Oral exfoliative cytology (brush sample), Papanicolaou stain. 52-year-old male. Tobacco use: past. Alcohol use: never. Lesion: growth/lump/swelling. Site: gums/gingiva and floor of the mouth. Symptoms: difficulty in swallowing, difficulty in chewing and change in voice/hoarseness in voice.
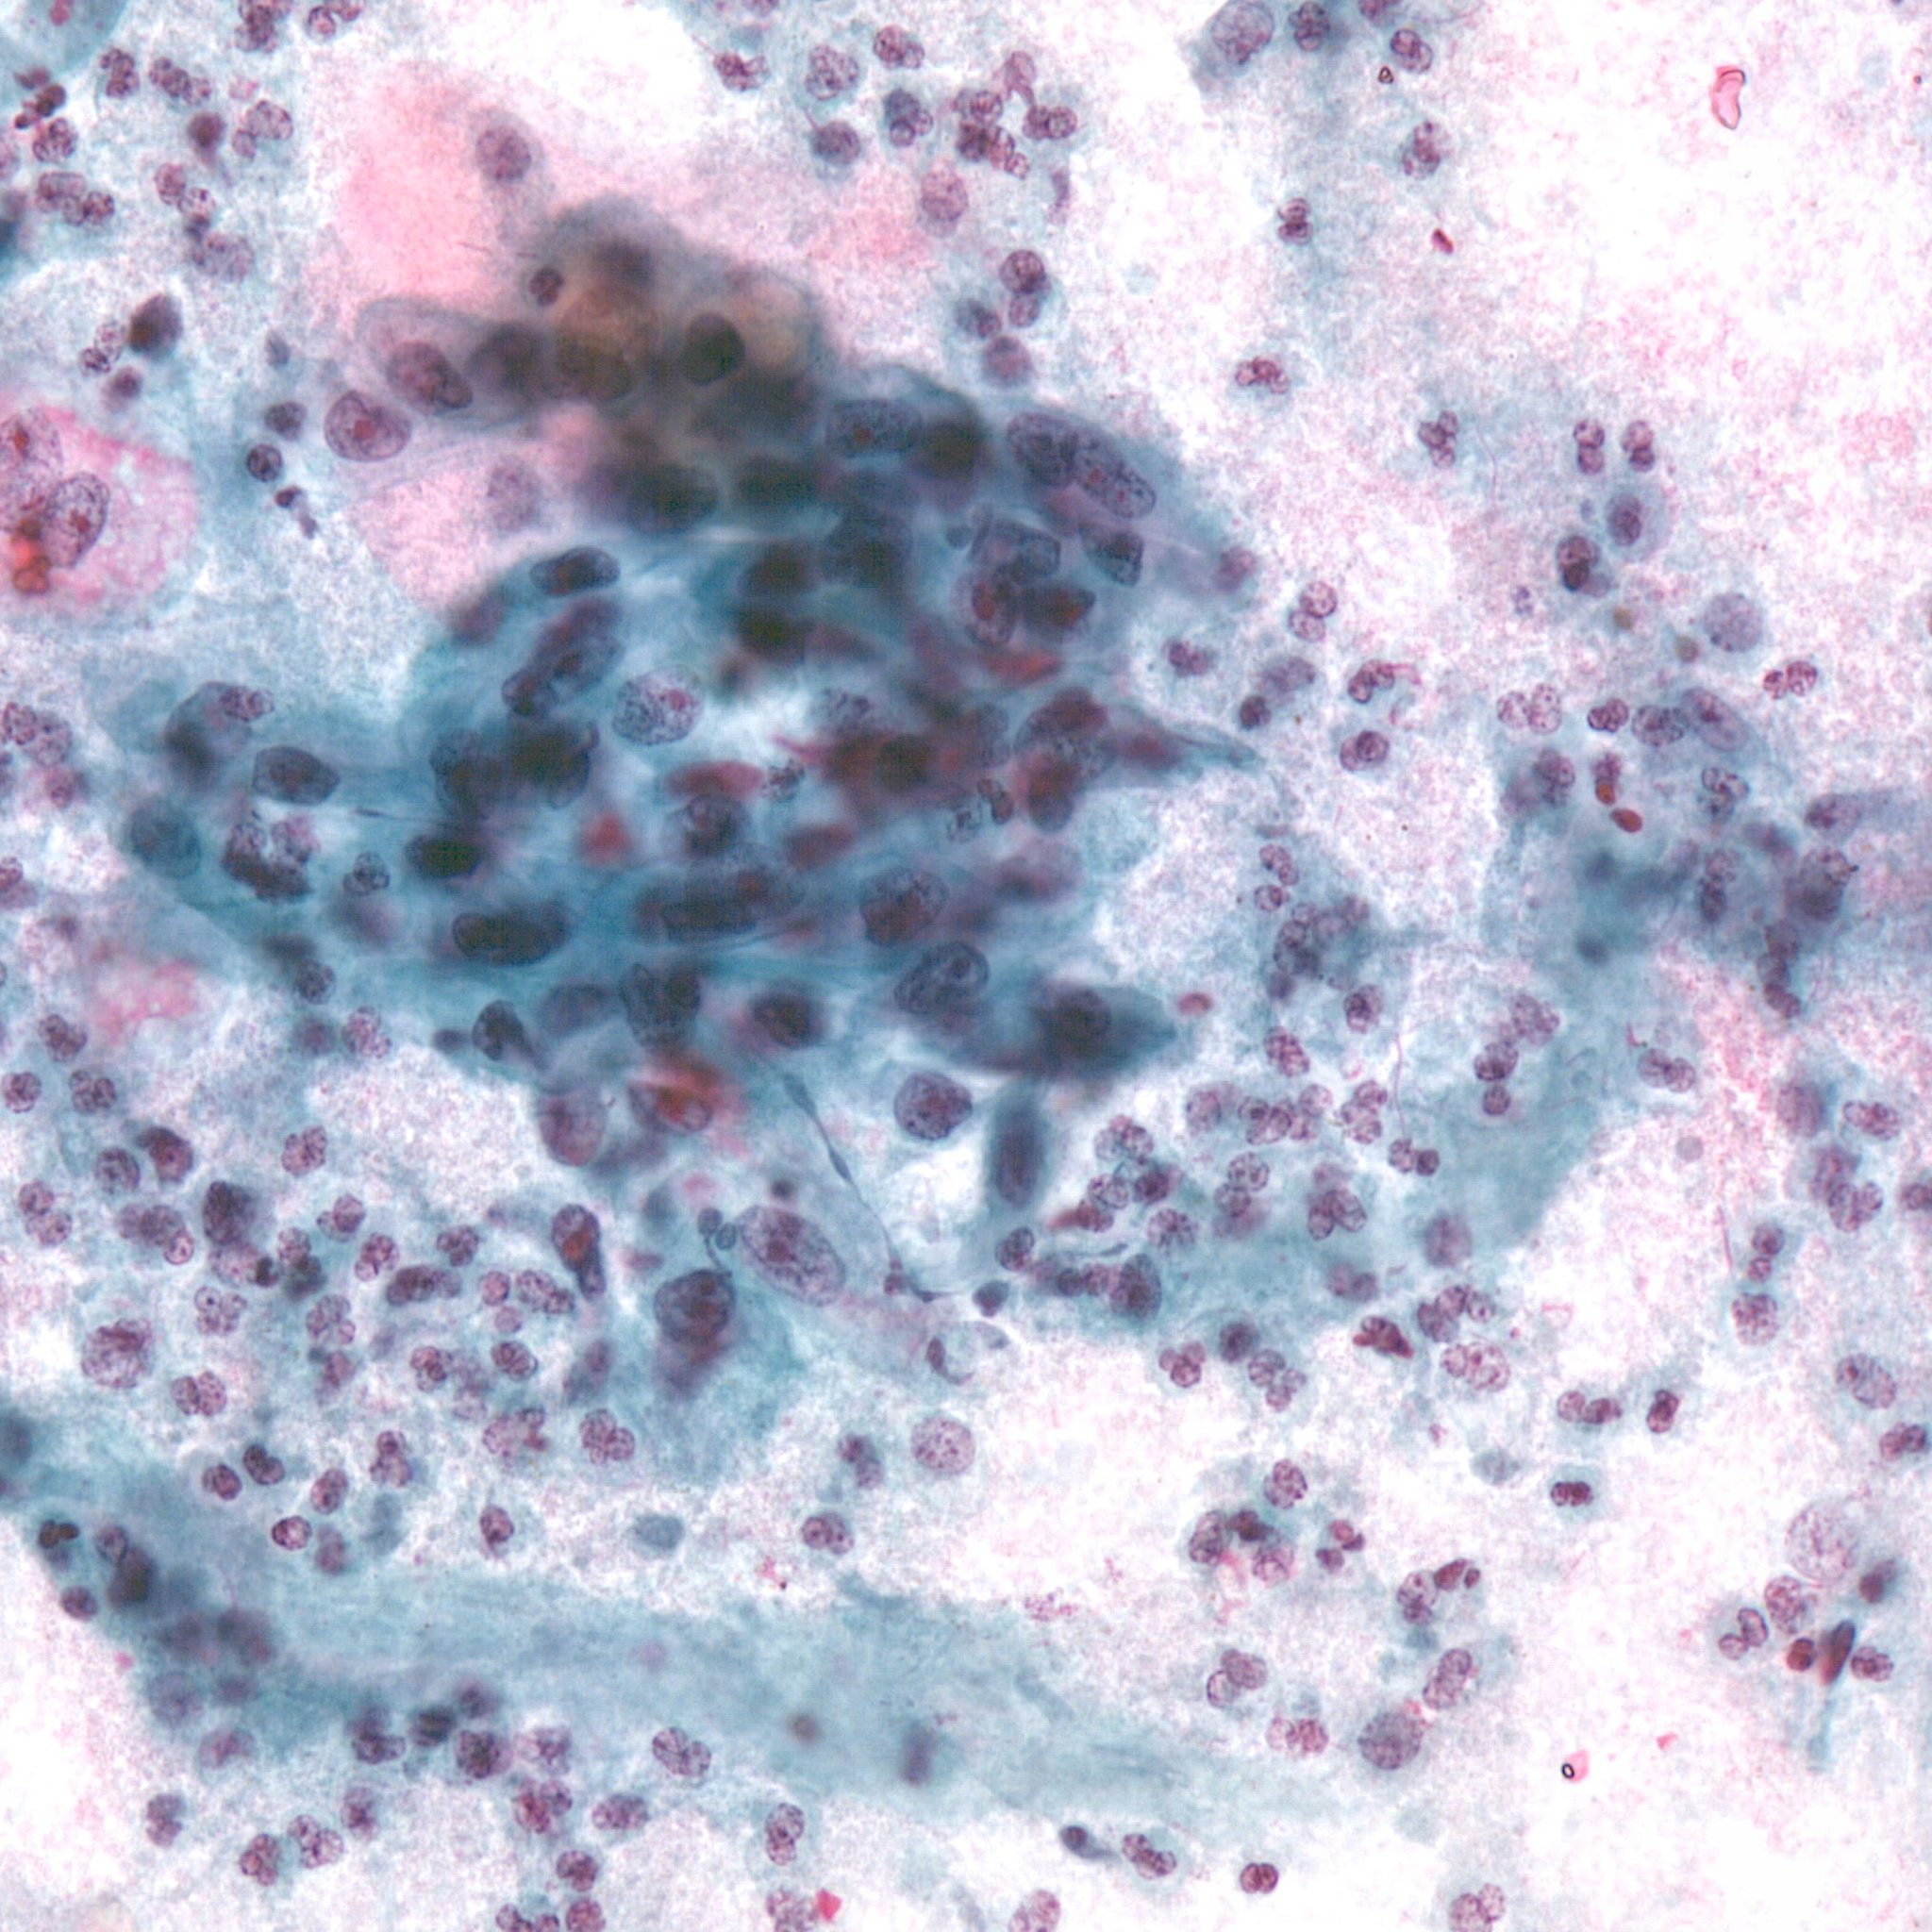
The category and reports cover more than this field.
The sample was graded category IV on a scale from I to IV: malignant cells with marked atypia.
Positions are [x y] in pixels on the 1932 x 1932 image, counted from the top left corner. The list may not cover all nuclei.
Nuclei: [1242 27]; [502 153]; [711 351]; [430 379]; [366 425]; [874 427]; [32 464]; [1111 472]; [69 519]; [1018 550]; [575 569]; [985 608]; [1733 622]; [561 653]; [661 707]; [1712 719]; [1657 727]; [1064 741]; [294 777]; [1833 817]; [166 841]; [901 907]; [940 981]; [934 1104]; [669 1111]; [571 1129]; [792 1255]; [695 1308]
First report, for the patient: Squamous cell carcinoma.
Second report, for this slide: Cell scant, binucleation, crumpled chromatin visible; SCC.